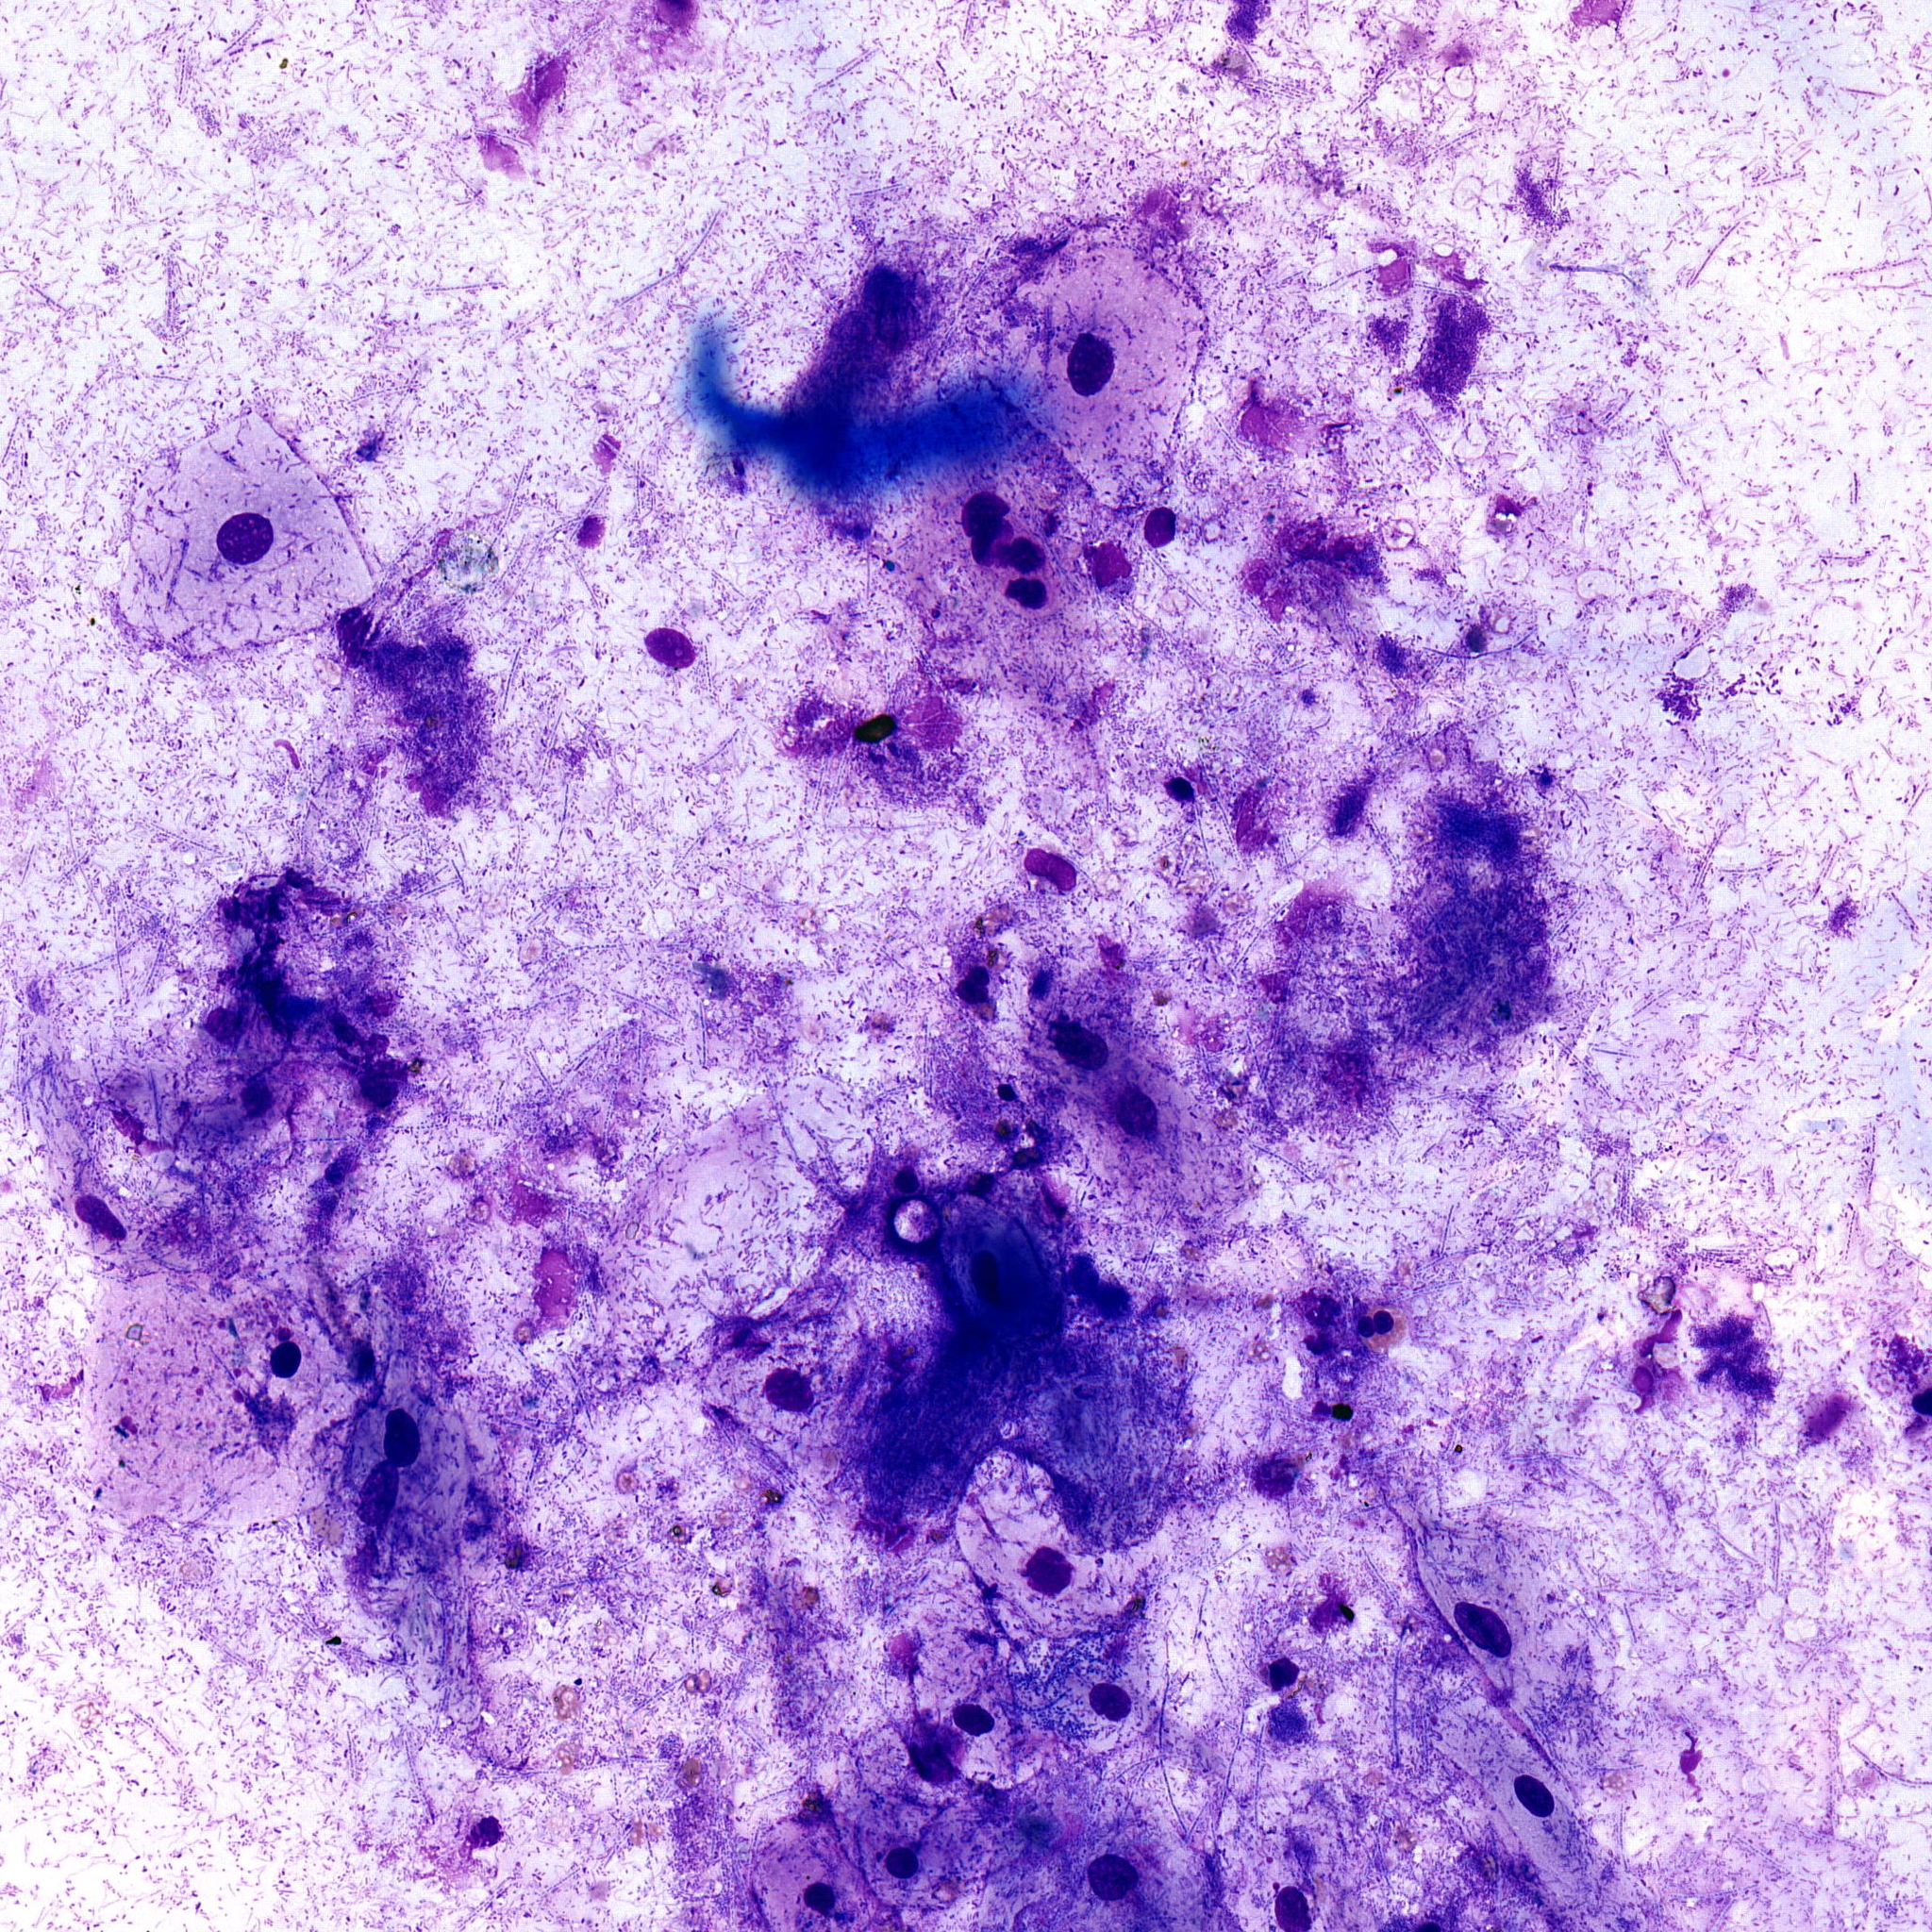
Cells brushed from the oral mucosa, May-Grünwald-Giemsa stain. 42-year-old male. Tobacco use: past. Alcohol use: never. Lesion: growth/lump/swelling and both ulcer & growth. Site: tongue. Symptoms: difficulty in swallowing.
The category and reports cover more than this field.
Cytological category of the sample: IV of IV, malignant cells.
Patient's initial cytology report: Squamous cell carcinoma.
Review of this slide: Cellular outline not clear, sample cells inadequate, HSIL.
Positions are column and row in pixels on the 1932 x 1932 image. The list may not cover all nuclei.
Nuclei: column 1091, row 364; column 986, row 515; column 1160, row 527; column 244, row 539; column 1027, row 556; column 220, row 1023; column 1082, row 1047; column 254, row 1100; column 1135, row 1114; column 984, row 1277; column 285, row 1361; column 790, row 1391; column 401, row 1437; column 378, row 1493; column 1048, row 1571; column 1482, row 1629; column 1110, row 1702; column 974, row 1719; column 1533, row 1795; column 902, row 1863; column 1112, row 1877; column 819, row 1899; column 1293, row 1909